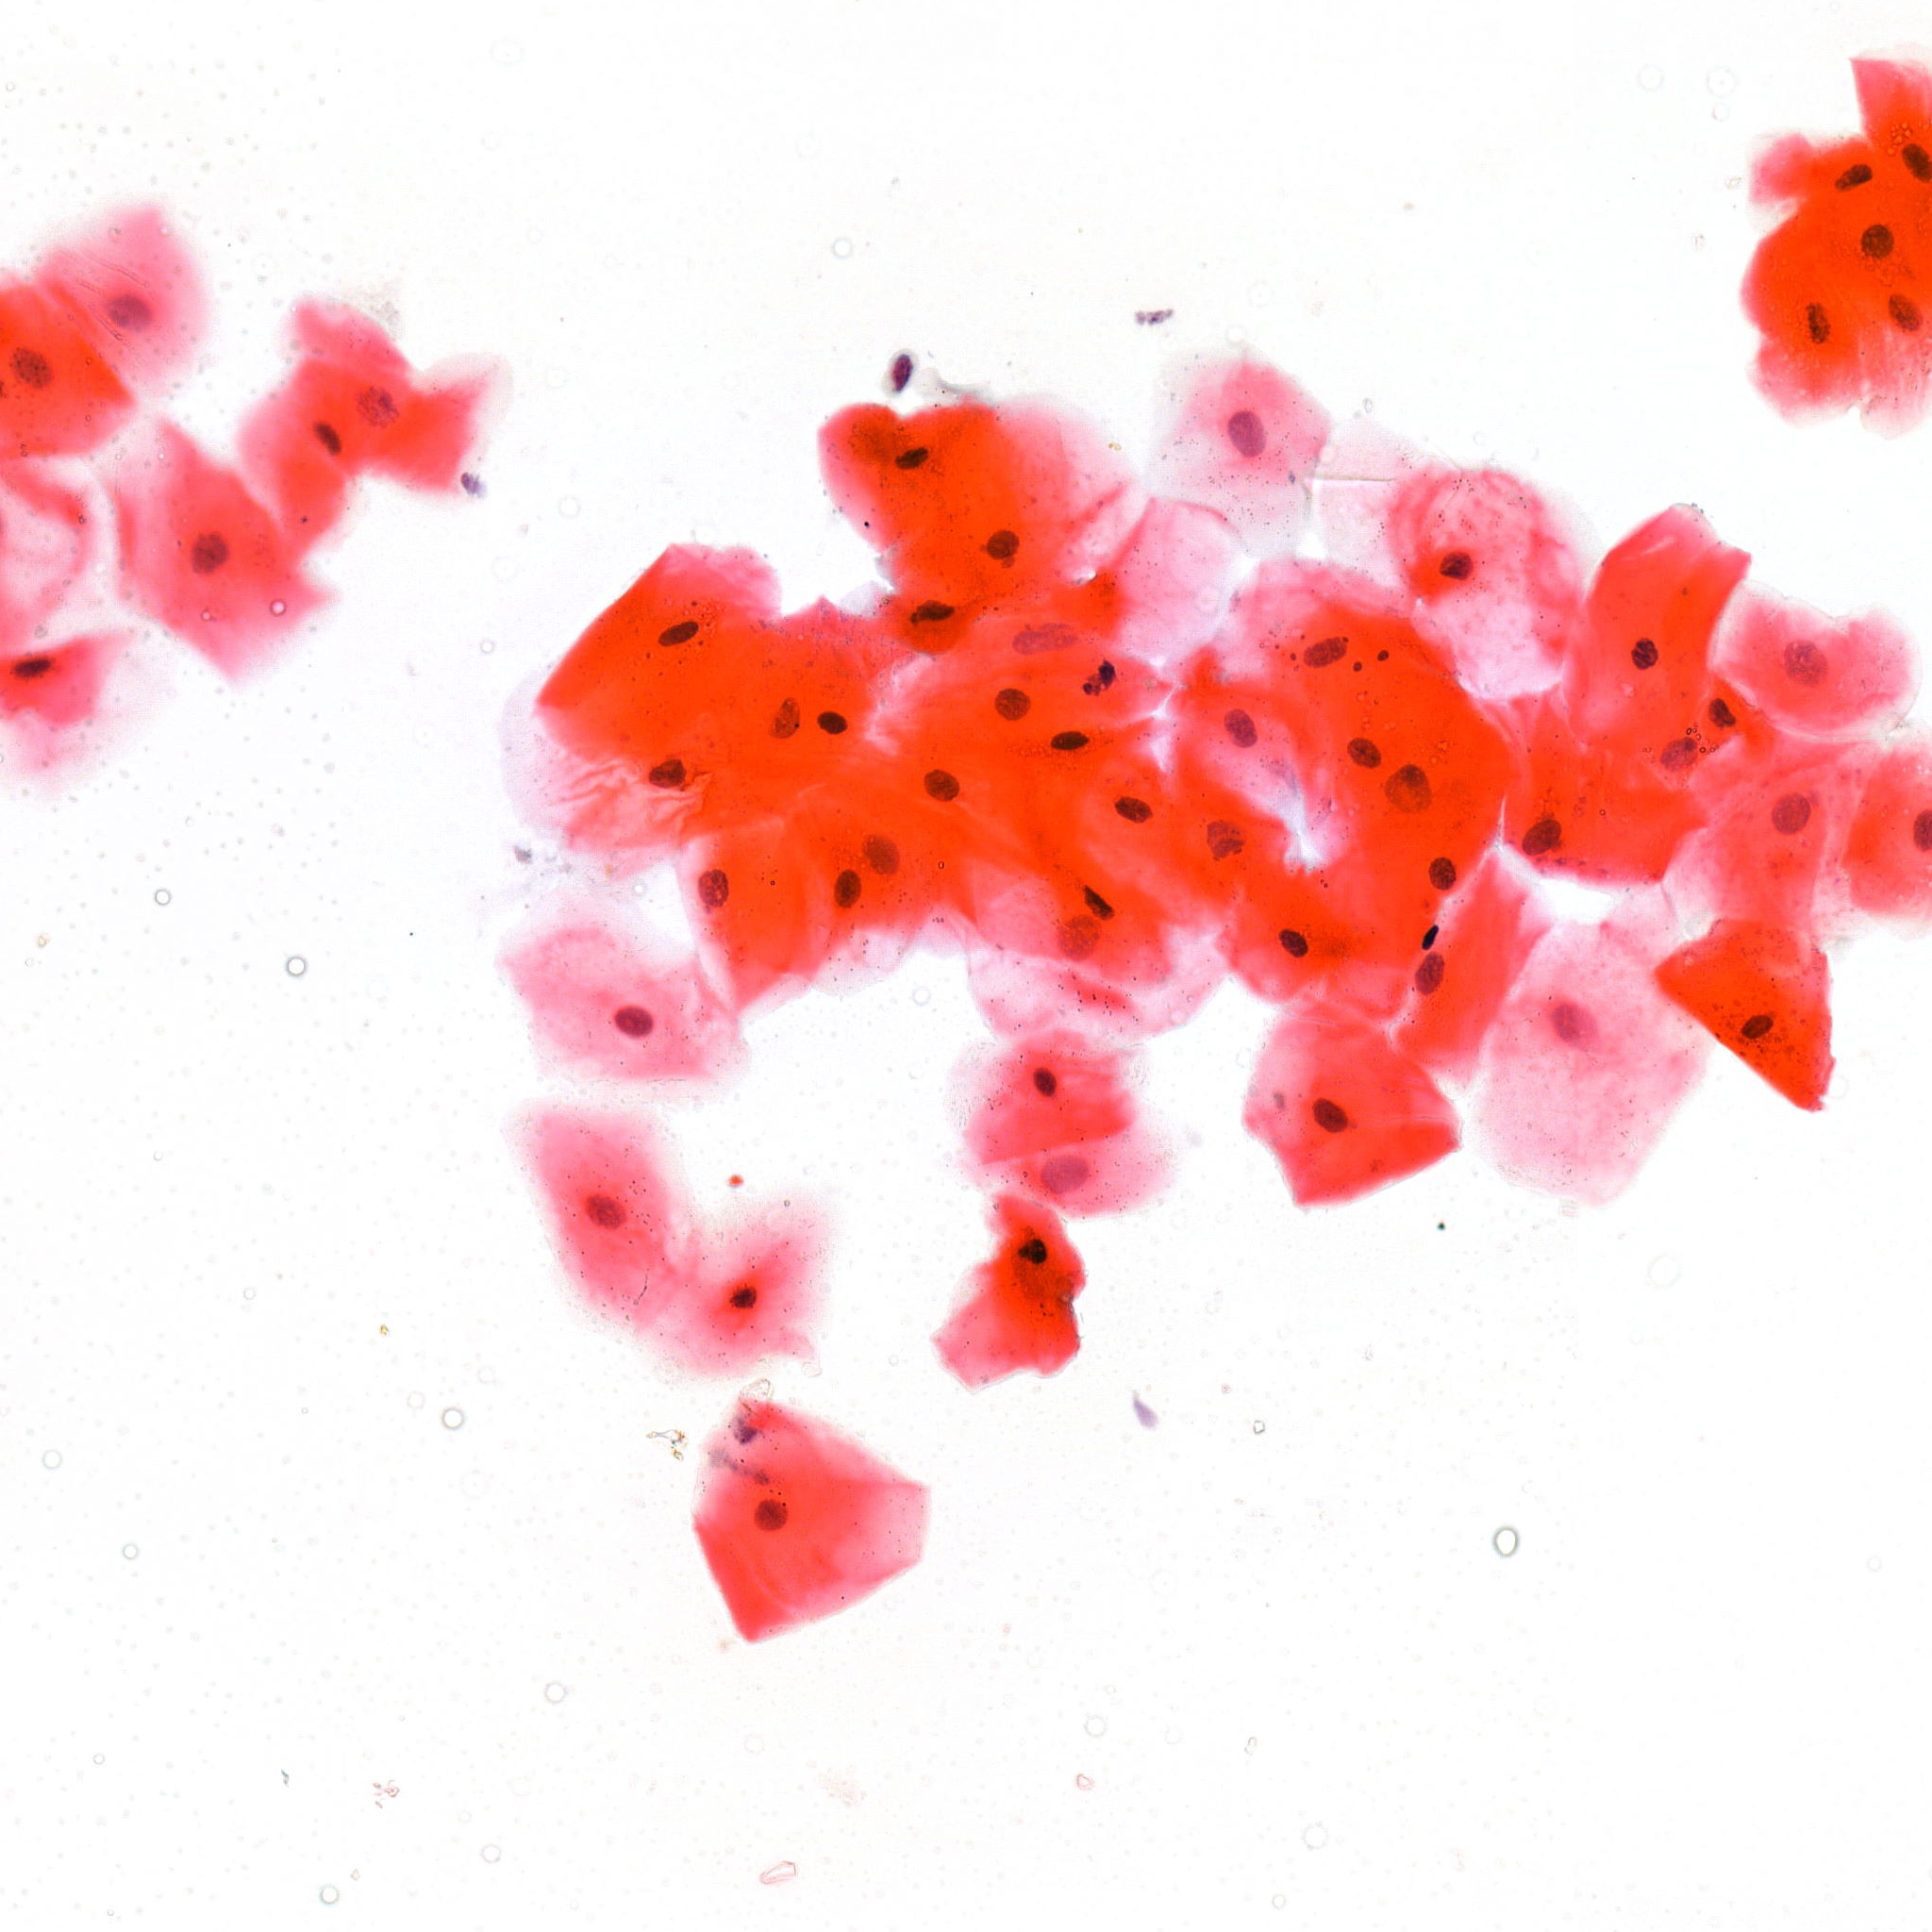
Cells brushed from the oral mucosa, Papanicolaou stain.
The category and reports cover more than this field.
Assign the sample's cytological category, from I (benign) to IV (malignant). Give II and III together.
Category I: benign squamous cells without atypia.
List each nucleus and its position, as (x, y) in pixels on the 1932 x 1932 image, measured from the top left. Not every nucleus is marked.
Nuclei: (1916, 162); (1854, 178); (1877, 241); (1905, 312); (129, 313); (1817, 323); (33, 368); (377, 406); (1246, 433); (911, 458); (1002, 548); (209, 552); (1455, 565); (678, 633); (1045, 639); (1325, 651); (1645, 654); (1805, 662); (1012, 704); (1722, 713); (784, 717); (1240, 728); (1363, 752); (1678, 753); (666, 773); (941, 785); (1407, 788); (1133, 809); (1791, 812); (1922, 829); (1541, 834); (1224, 839); (881, 854); (1441, 873); (847, 888); (713, 889); (1292, 942); (1429, 973); (633, 1021); (1573, 1025); (1756, 1026); (1044, 1082); (1329, 1115); (1064, 1174); (605, 1211); (743, 1297); (770, 1515)
Original report on the patient: Normal.
Later read of this slide: Normal clusters.